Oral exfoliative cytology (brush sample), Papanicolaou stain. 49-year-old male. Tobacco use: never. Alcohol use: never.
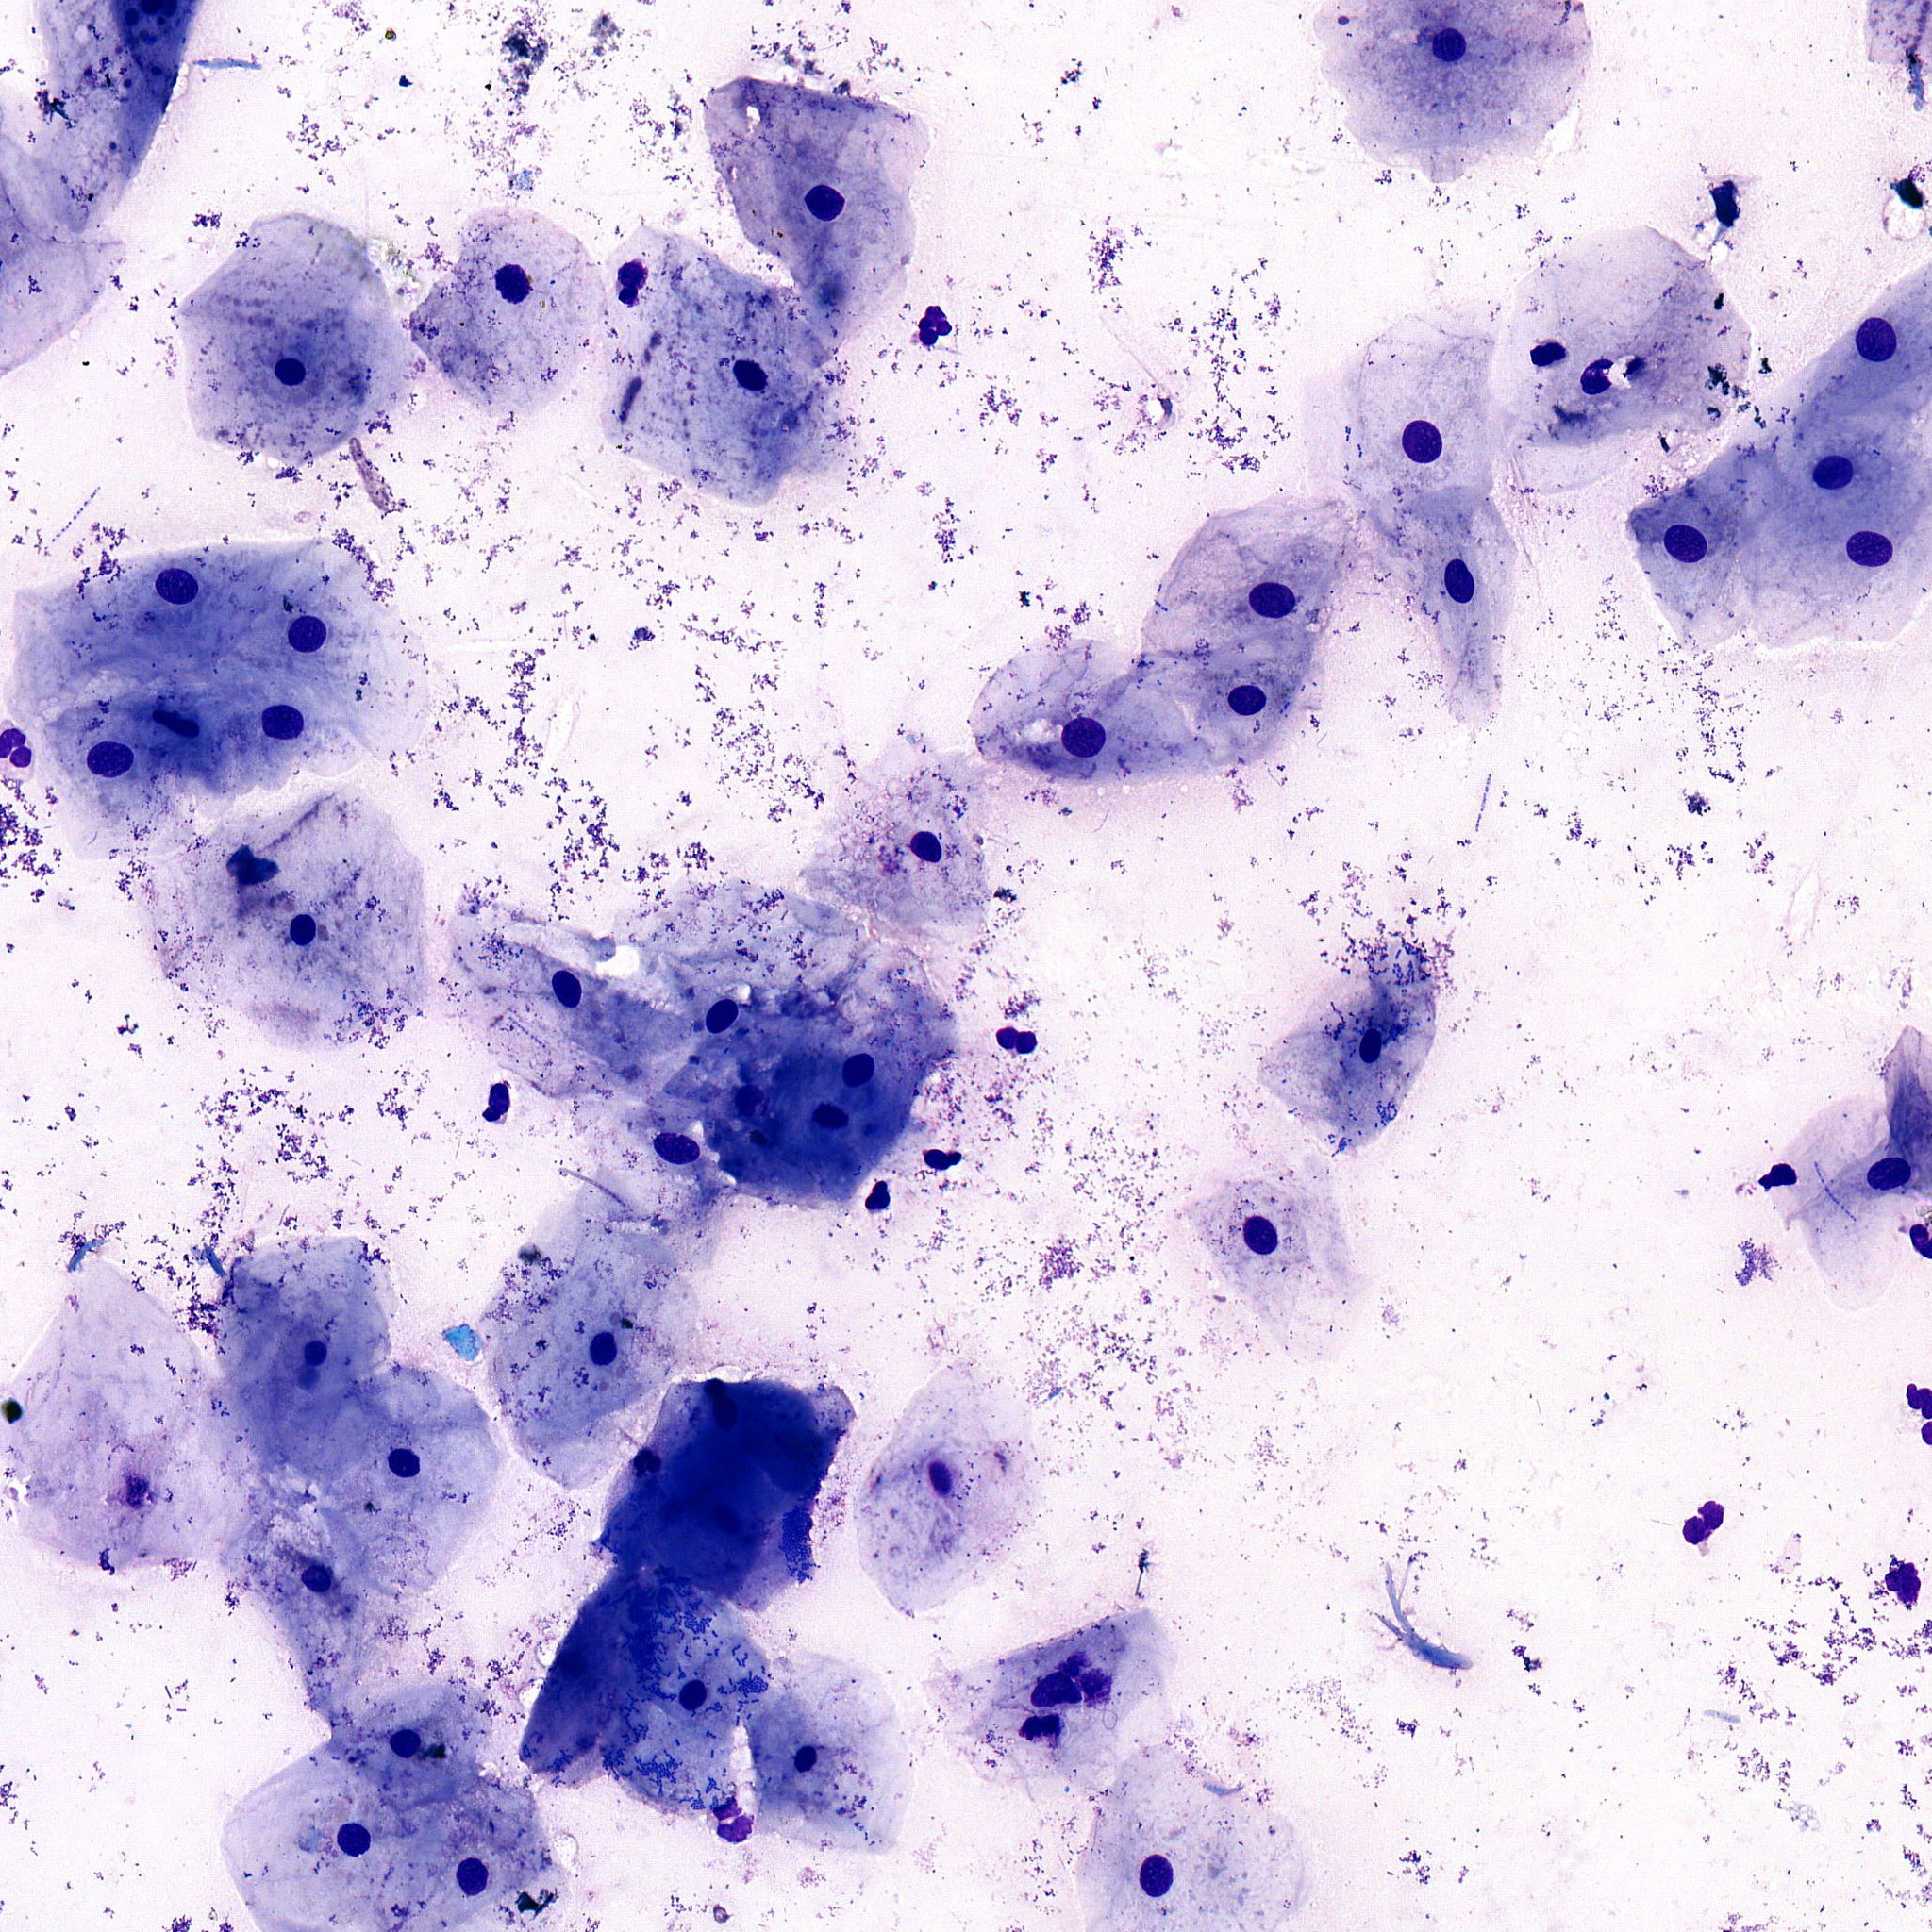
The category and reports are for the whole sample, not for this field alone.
Cytological category of the sample: I of IV, normal or benign squamous epithelial cells, no cytological atypia.
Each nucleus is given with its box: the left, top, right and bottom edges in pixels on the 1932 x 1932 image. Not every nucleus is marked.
Nuclei: left=1433, top=28, right=1466, bottom=63; left=805, top=184, right=844, bottom=221; left=495, top=265, right=528, bottom=303; left=1856, top=317, right=1896, bottom=363; left=1531, top=342, right=1567, bottom=366; left=275, top=358, right=306, bottom=385; left=734, top=359, right=767, bottom=390; left=1582, top=361, right=1613, bottom=392; left=1402, top=421, right=1441, bottom=463; left=1813, top=457, right=1854, bottom=490; left=1664, top=524, right=1707, bottom=563; left=1846, top=531, right=1893, bottom=567; left=1445, top=559, right=1474, bottom=604; left=156, top=568, right=198, bottom=604; left=1249, top=582, right=1295, bottom=618; left=289, top=616, right=326, bottom=652; left=1228, top=685, right=1266, bottom=715; left=263, top=705, right=303, bottom=739; left=1062, top=718, right=1105, bottom=756; left=87, top=741, right=133, bottom=777; left=909, top=831, right=941, bottom=862; left=290, top=914, right=315, bottom=946; left=553, top=970, right=582, bottom=1007; left=706, top=999, right=738, bottom=1032; left=1359, top=1029, right=1381, bottom=1063; left=842, top=1056, right=874, bottom=1086; left=736, top=1087, right=763, bottom=1116; left=812, top=1105, right=846, bottom=1126; left=655, top=1133, right=700, bottom=1164; left=1868, top=1158, right=1910, bottom=1189; left=1244, top=1217, right=1276, bottom=1254; left=591, top=1332, right=616, bottom=1365; left=305, top=1341, right=327, bottom=1366; left=389, top=1449, right=420, bottom=1477; left=928, top=1459, right=951, bottom=1495; left=126, top=1478, right=147, bottom=1508; left=710, top=1505, right=742, bottom=1534; left=302, top=1565, right=331, bottom=1592; left=1030, top=1672, right=1081, bottom=1706; left=680, top=1680, right=708, bottom=1711; left=1022, top=1714, right=1061, bottom=1740; left=390, top=1729, right=421, bottom=1759; left=795, top=1745, right=816, bottom=1774; left=715, top=1797, right=741, bottom=1819; left=719, top=1815, right=754, bottom=1843; left=338, top=1824, right=370, bottom=1857; left=1139, top=1854, right=1173, bottom=1898; left=456, top=1858, right=489, bottom=1895
Original report on the patient: Normal.
Later read of this slide: NILM.